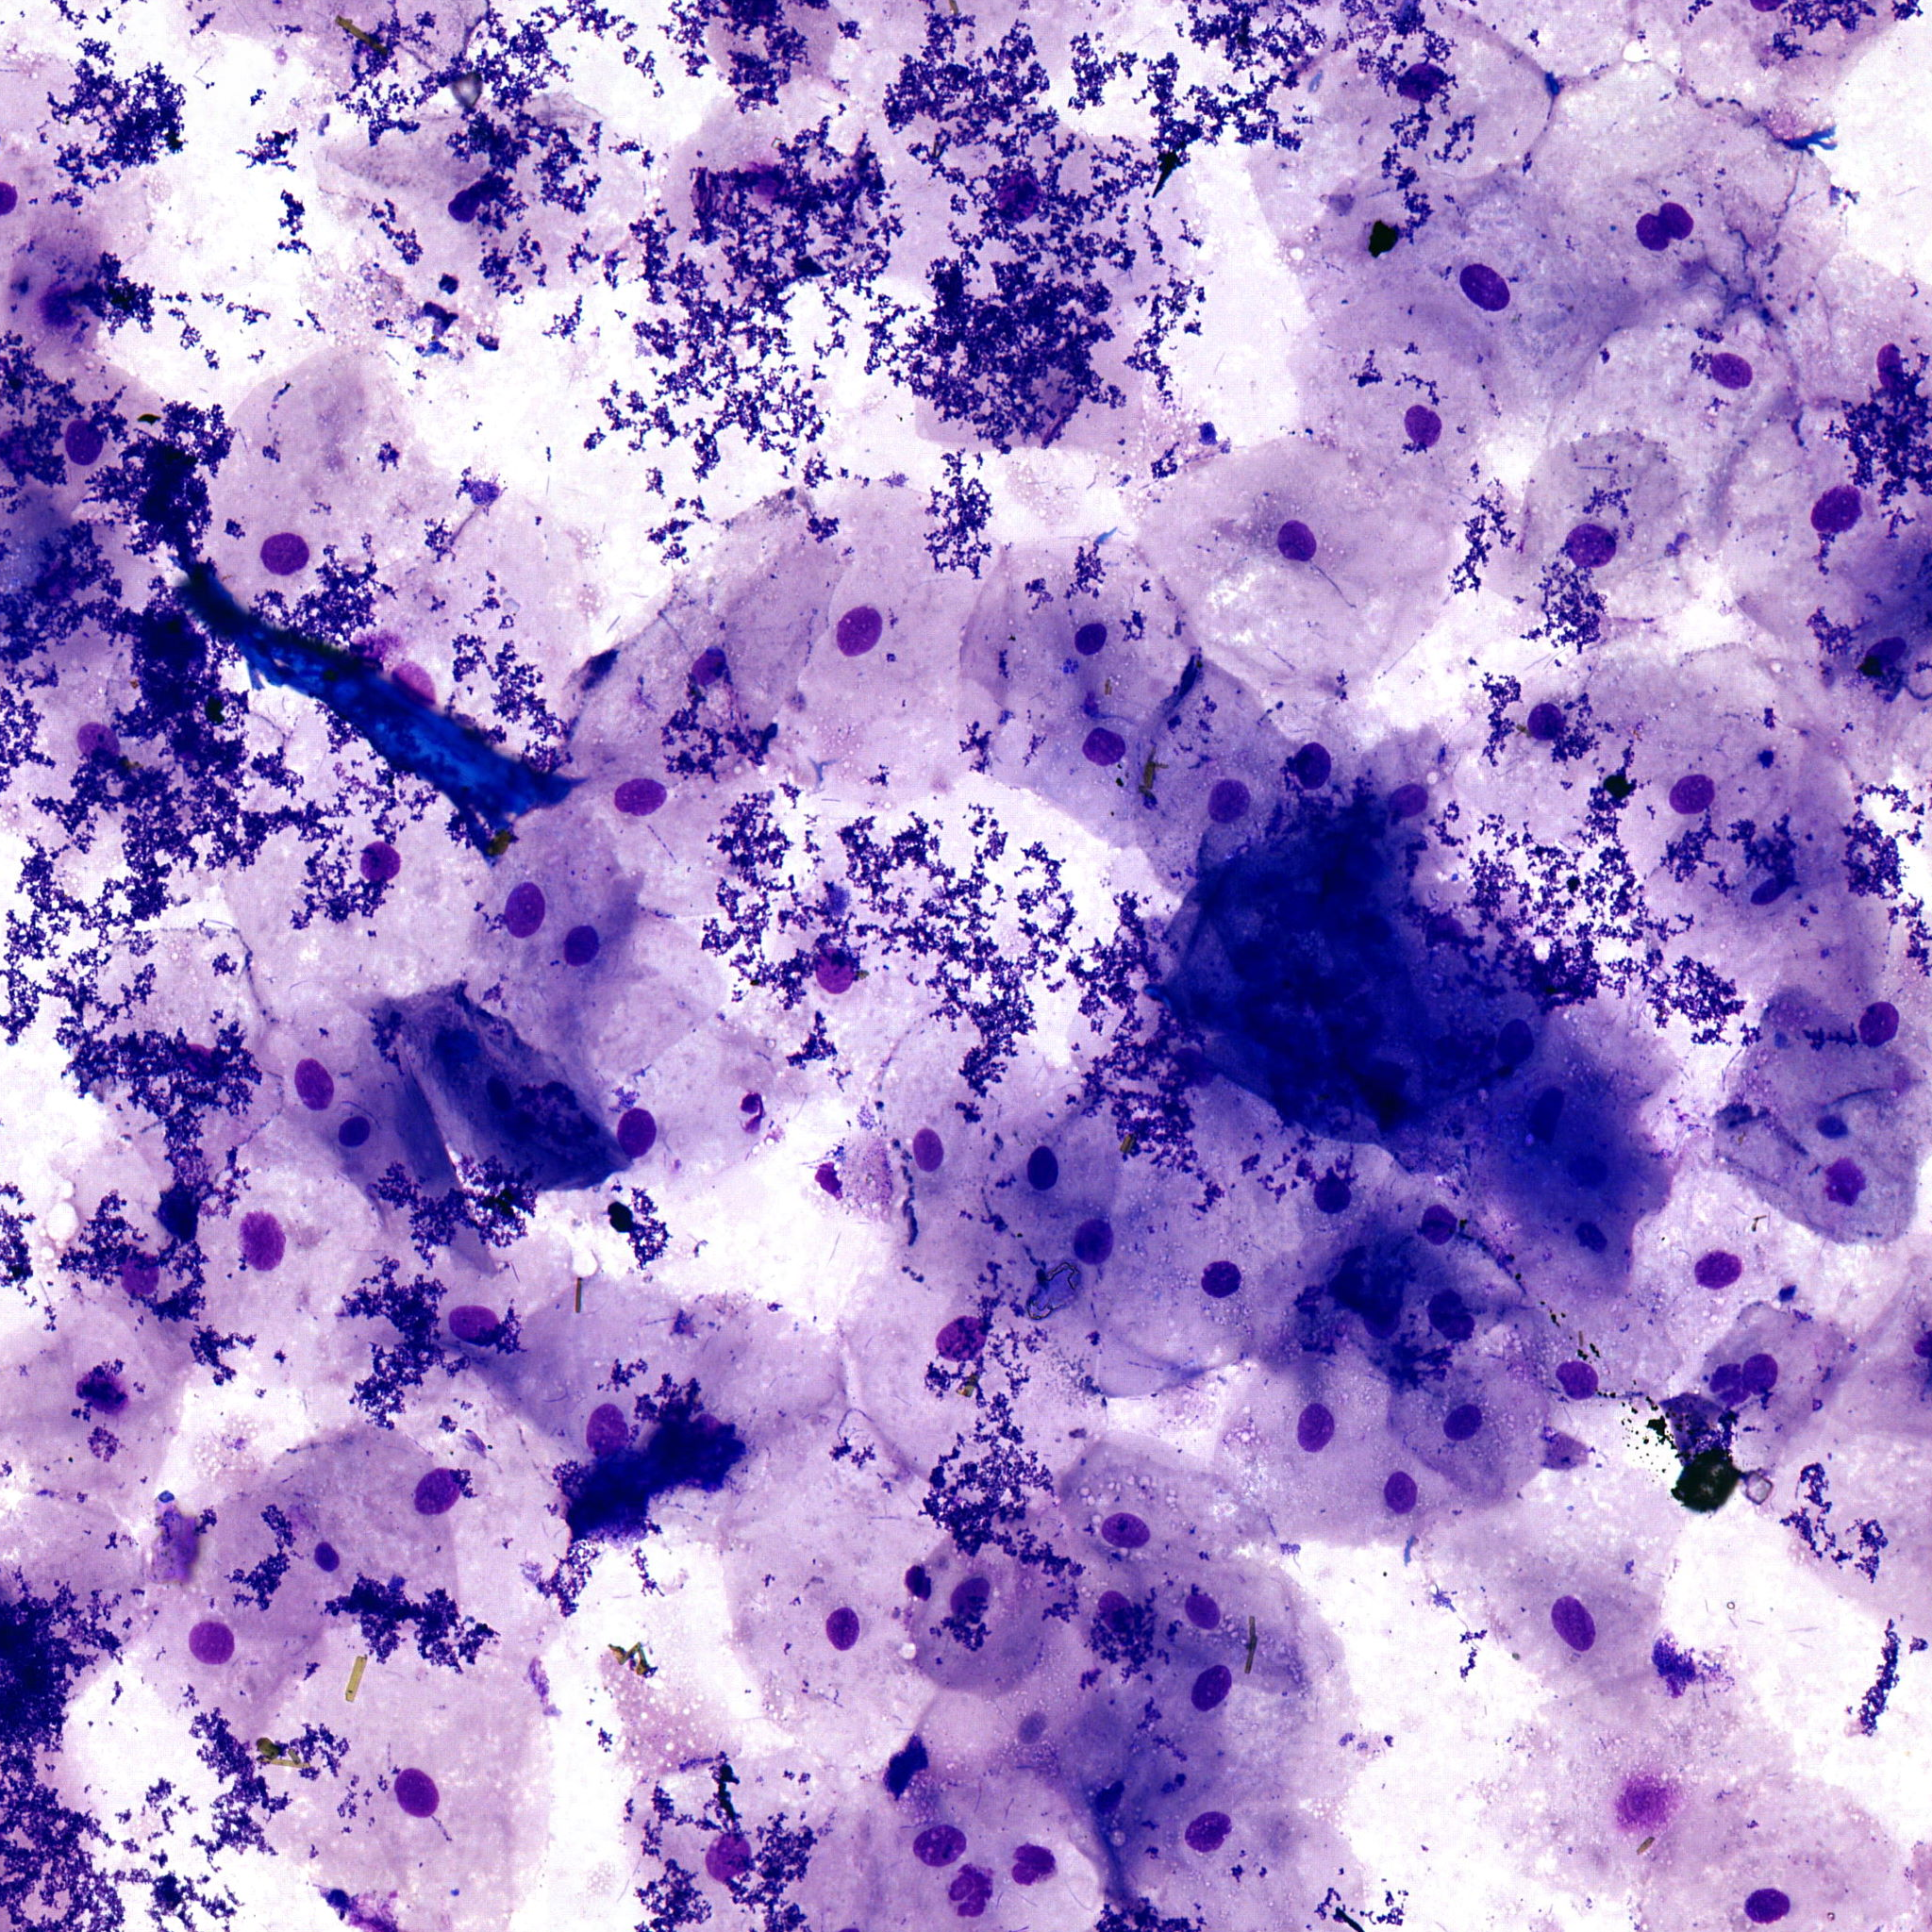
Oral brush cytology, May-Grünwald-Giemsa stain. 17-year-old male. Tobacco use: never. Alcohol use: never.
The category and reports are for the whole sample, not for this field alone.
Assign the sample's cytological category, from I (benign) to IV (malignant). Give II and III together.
Category I: normal or benign squamous epithelial cells, no cytological atypia.
First report, for the patient: Normal.
Second report, for this slide: NILM.
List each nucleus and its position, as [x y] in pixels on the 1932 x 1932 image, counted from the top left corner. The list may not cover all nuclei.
Nuclei: [1768 6]; [1423 83]; [1677 221]; [1651 233]; [1485 288]; [1732 372]; [1424 425]; [83 442]; [1836 509]; [1298 541]; [1591 545]; [284 555]; [859 632]; [1091 640]; [709 666]; [1104 746]; [1692 793]; [641 797]; [1408 801]; [1230 803]; [382 862]; [526 910]; [582 945]; [834 971]; [1879 1024]; [1514 1042]; [316 1085]; [500 1096]; [638 1134]; [929 1149]; [1043 1168]; [1587 1171]; [1333 1193]; [1094 1242]; [263 1242]; [1718 1269]; [139 1274]; [1221 1279]; [473 1325]; [961 1338]; [1761 1373]; [1577 1381]; [100 1393]; [1463 1422]; [1316 1428]; [607 1431]; [441 1491]; [1400 1493]; [1127 1530]; [970 1598]; [1115 1611]; [1203 1612]; [1573 1624]; [843 1630]; [212 1642]; [1212 1689]; [1032 1727]; [416 1793]; [1207 1832]; [940 1846]; [729 1858]; [1767 1907]